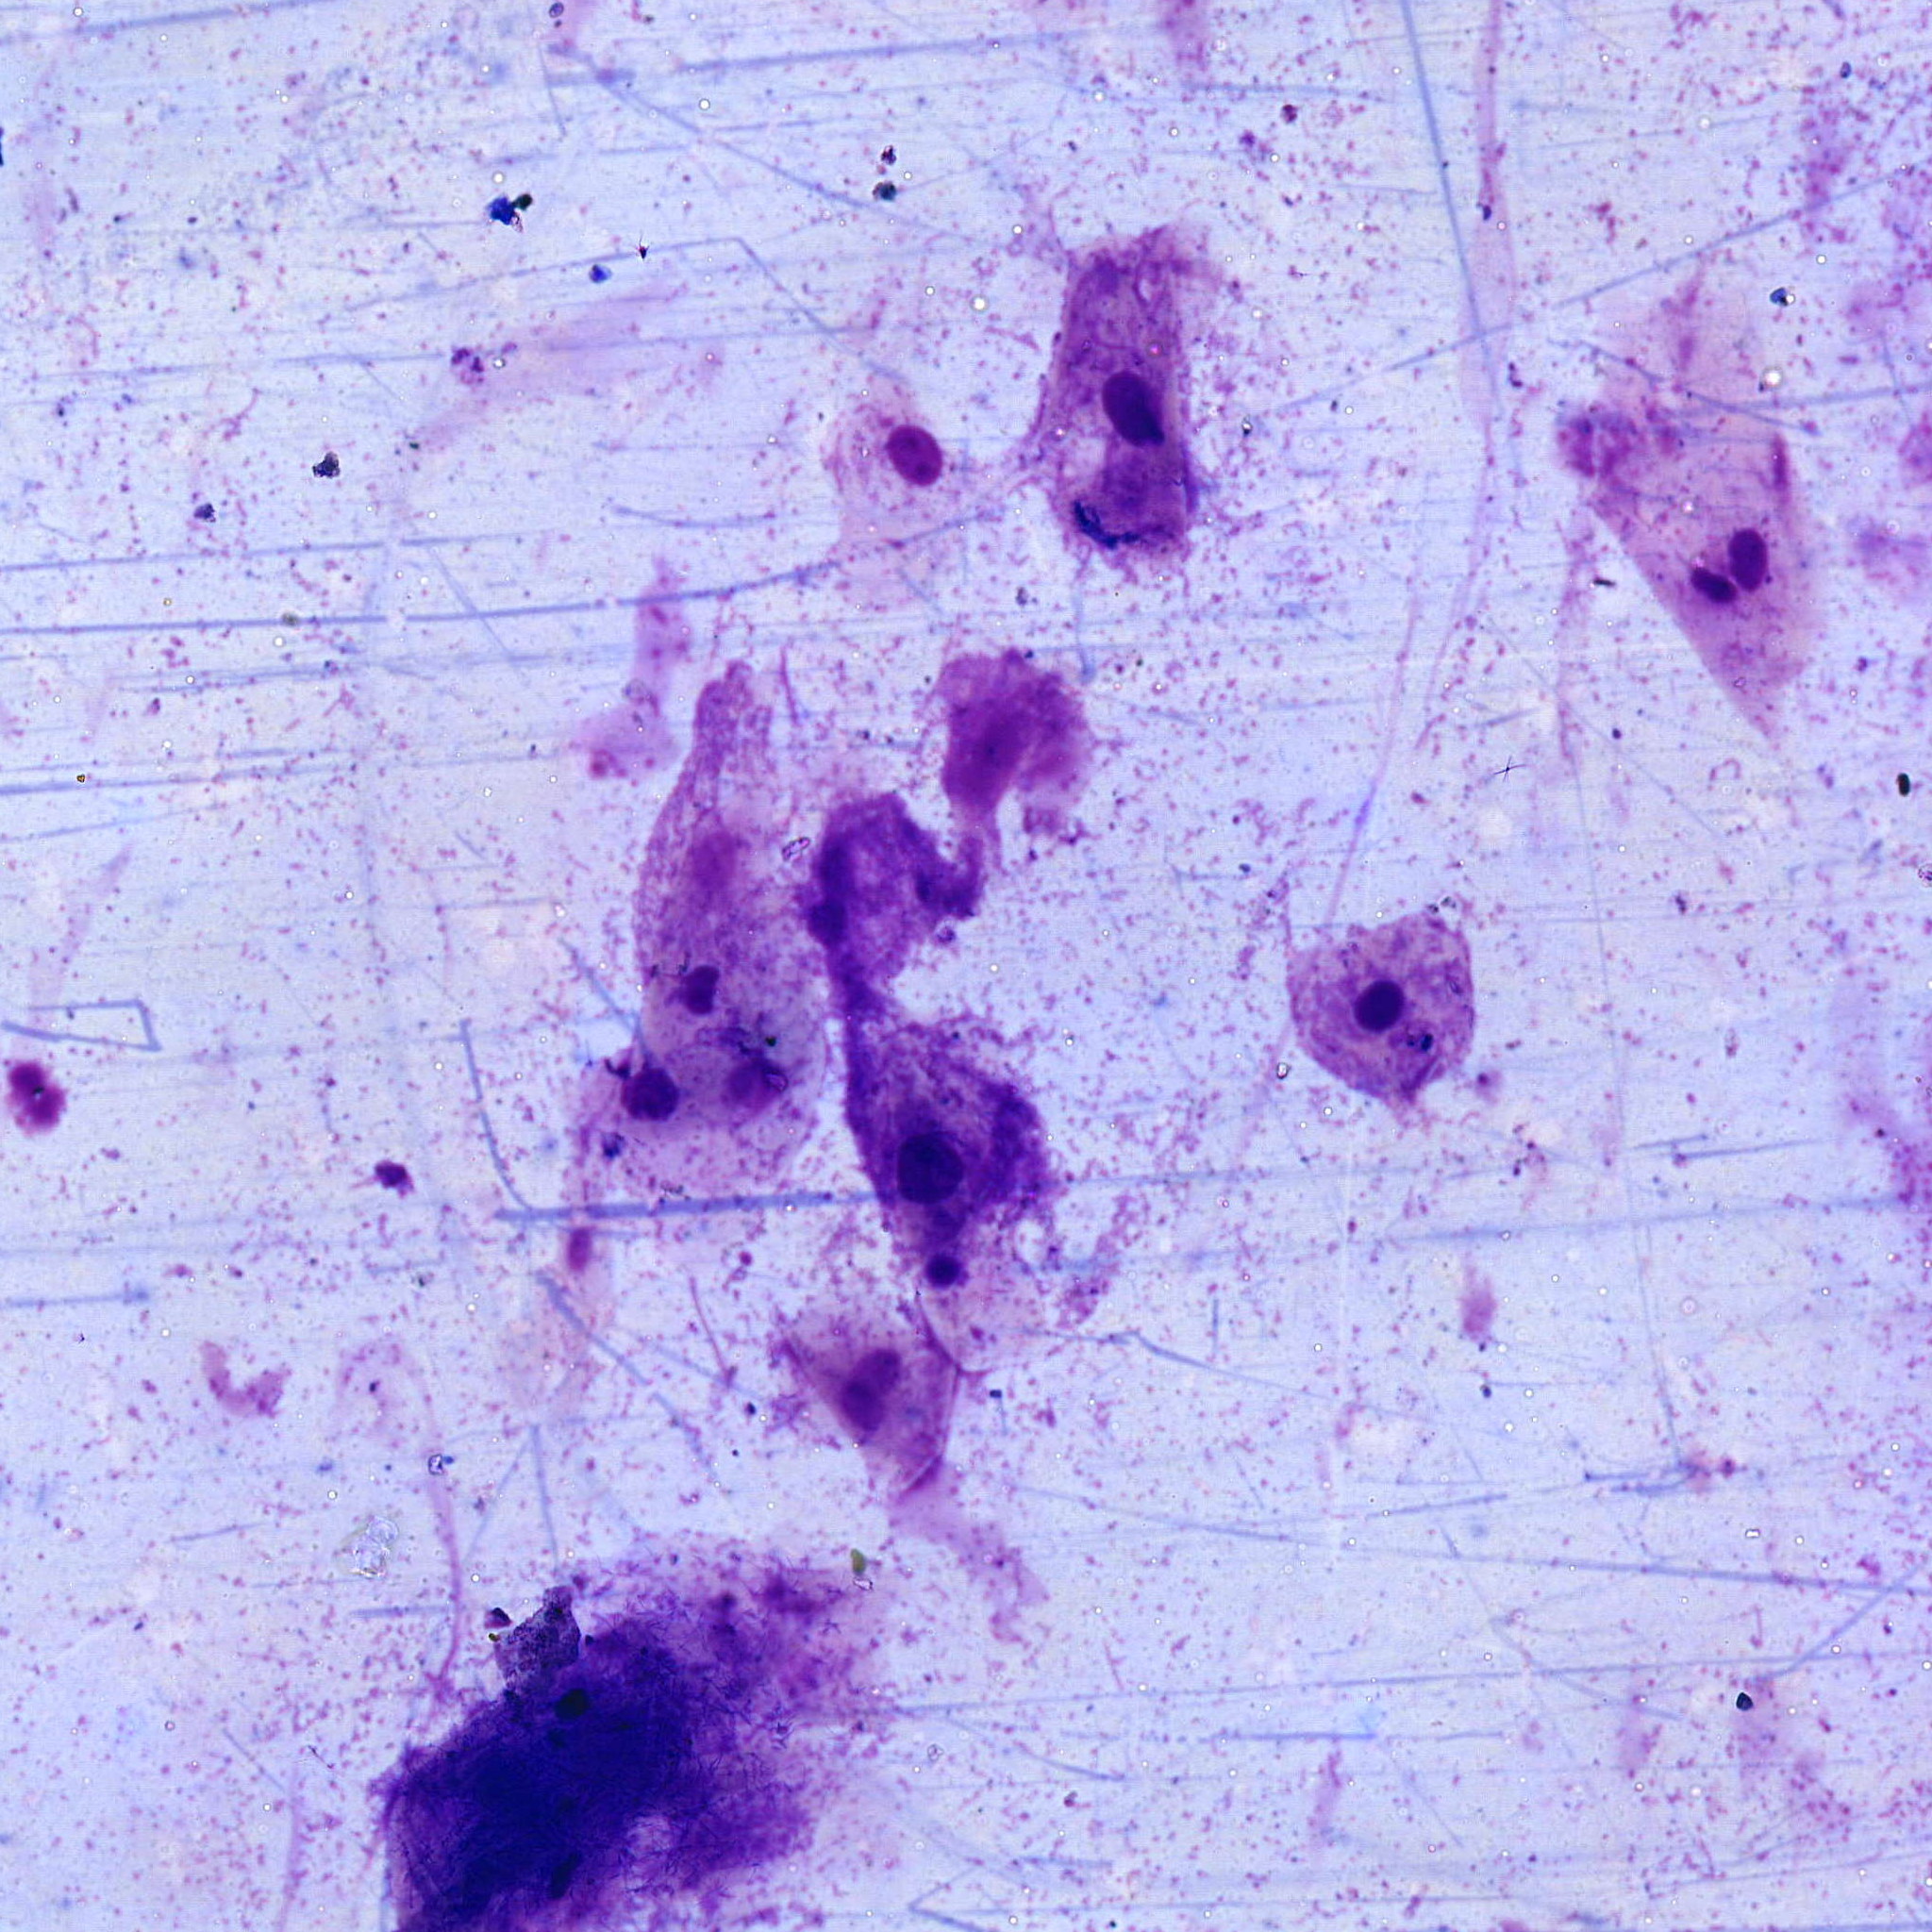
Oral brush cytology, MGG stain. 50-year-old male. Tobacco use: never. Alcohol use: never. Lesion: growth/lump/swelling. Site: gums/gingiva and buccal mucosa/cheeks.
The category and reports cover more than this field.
The sample was graded category IV on a scale from I to IV: malignant cells with marked atypia.
First report, for the patient: Squamous cell carcinoma.
Second report, for this slide: Atypical cells; SCC.
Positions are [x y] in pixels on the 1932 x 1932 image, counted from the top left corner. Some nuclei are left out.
Nuclei: [1133 408]; [916 454]; [1749 561]; [827 922]; [700 991]; [1378 1007]; [649 1094]; [929 1167]; [869 1390]